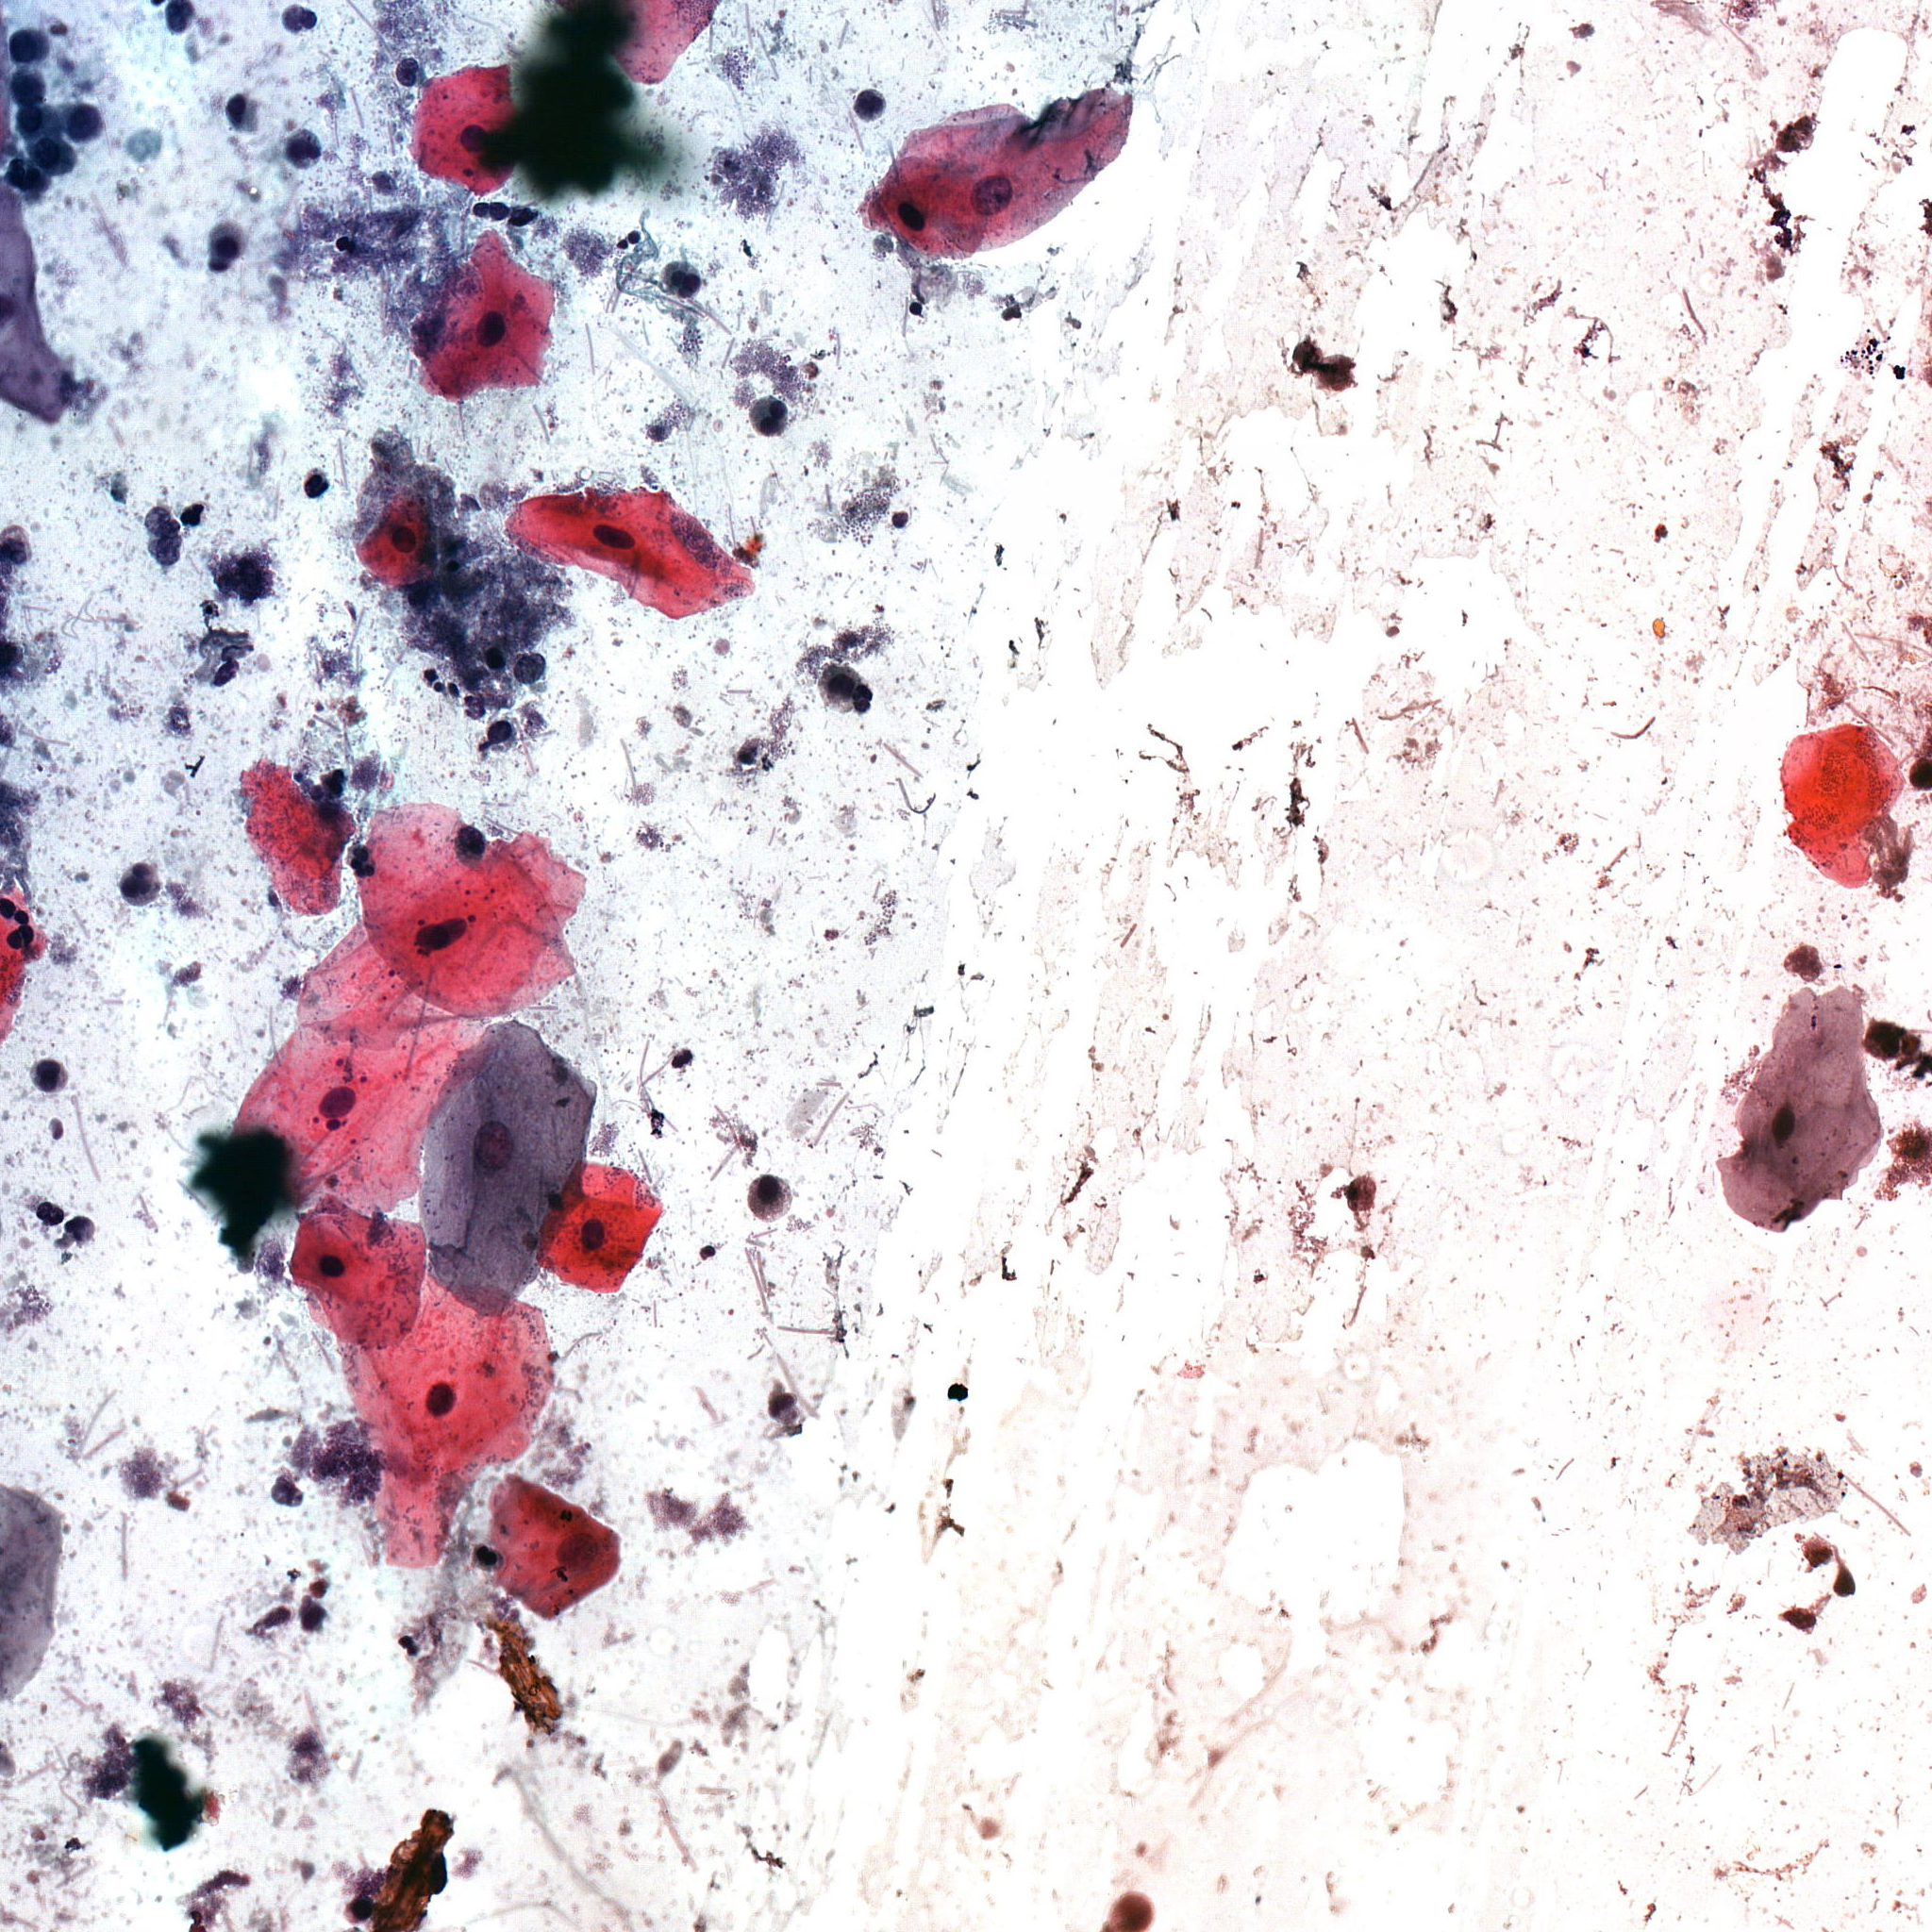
Cells brushed from the oral mucosa, Pap stain.
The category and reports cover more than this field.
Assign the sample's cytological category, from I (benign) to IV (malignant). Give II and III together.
Category I: benign squamous cells without atypia.
Patient's initial cytology report: Normal.
Review of this slide: NILM.
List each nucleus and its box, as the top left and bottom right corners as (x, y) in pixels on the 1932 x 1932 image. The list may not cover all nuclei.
Nuclei: (461, 125), (486, 150); (971, 175), (1013, 214); (899, 205), (924, 228); (476, 310), (506, 346); (593, 525), (634, 548); (391, 525), (416, 553); (417, 918), (465, 947); (318, 1086), (357, 1119); (1774, 1108), (1794, 1144); (474, 1122), (515, 1175); (582, 1219), (604, 1251); (322, 1257), (344, 1275); (428, 1383), (455, 1415); (558, 1535), (598, 1569)